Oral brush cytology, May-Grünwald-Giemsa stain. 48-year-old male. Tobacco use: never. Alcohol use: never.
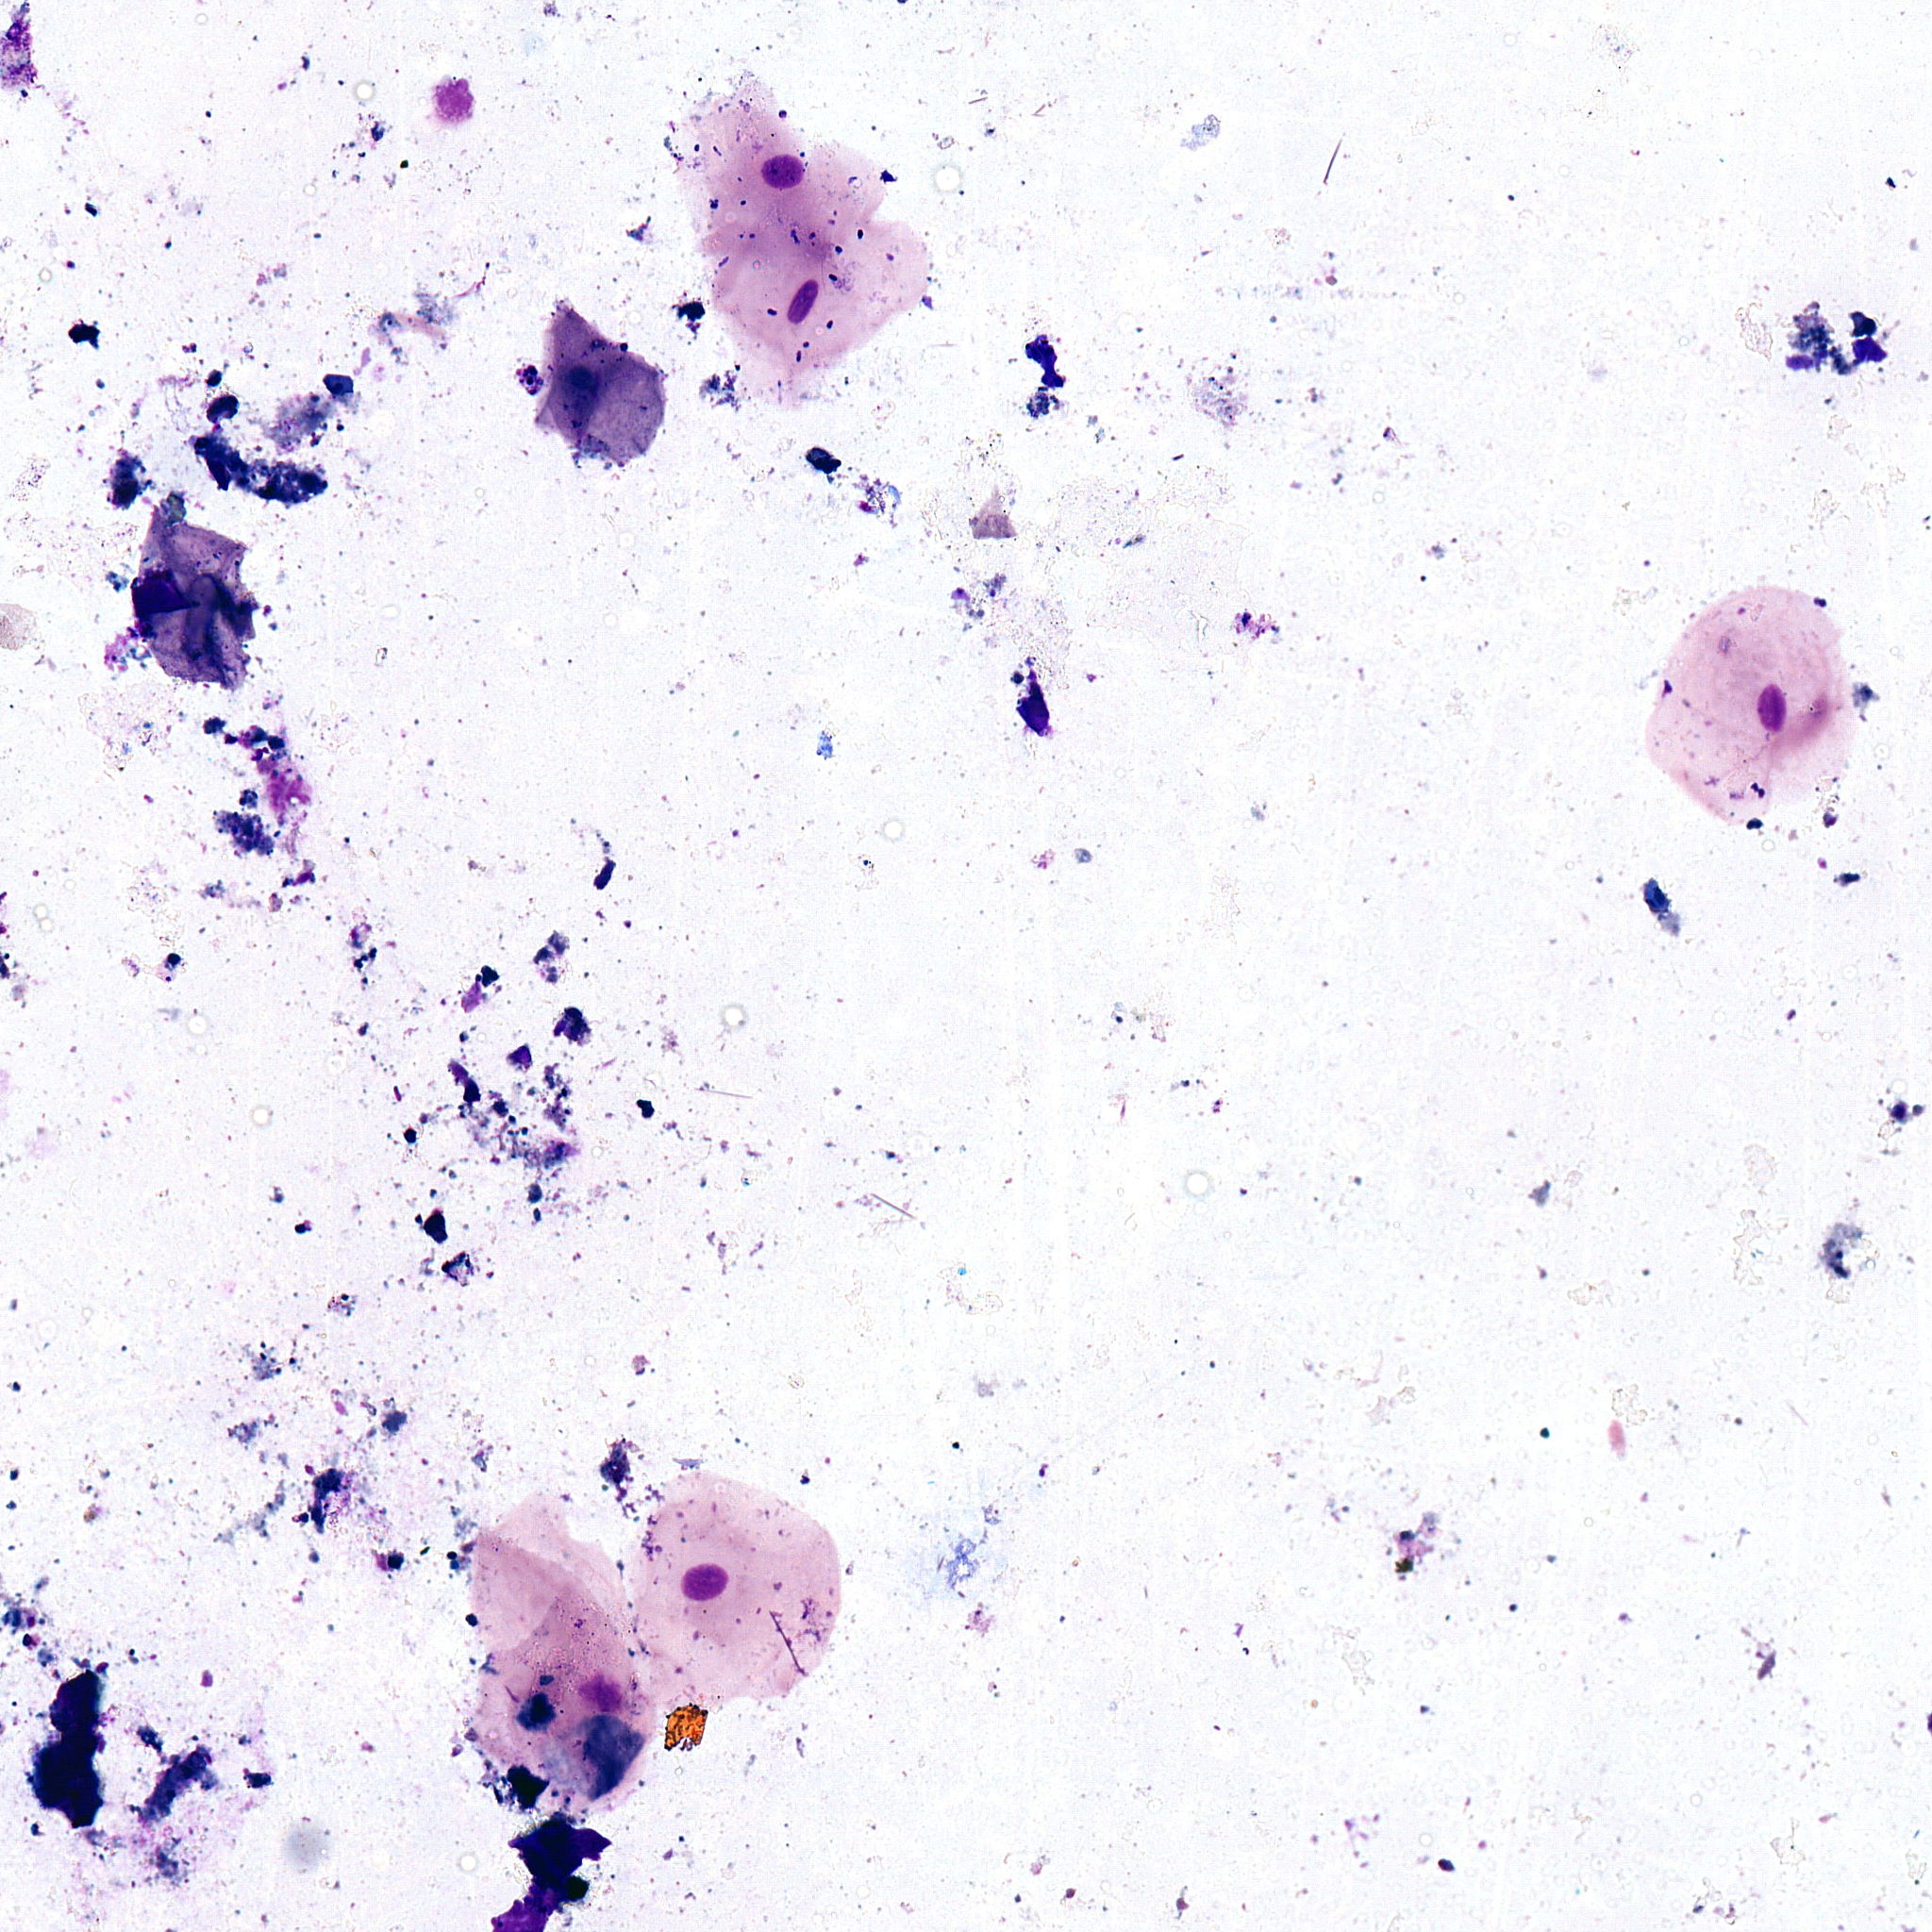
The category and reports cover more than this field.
Sample category I (scale I to IV): benign squamous cells without atypia.
First report, for the patient: Normal.
Second report, for this slide: NILM.
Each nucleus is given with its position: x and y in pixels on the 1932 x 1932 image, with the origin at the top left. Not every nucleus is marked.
Nuclei: x=783, y=172; x=803, y=302; x=1773, y=708; x=705, y=1581; x=602, y=1695